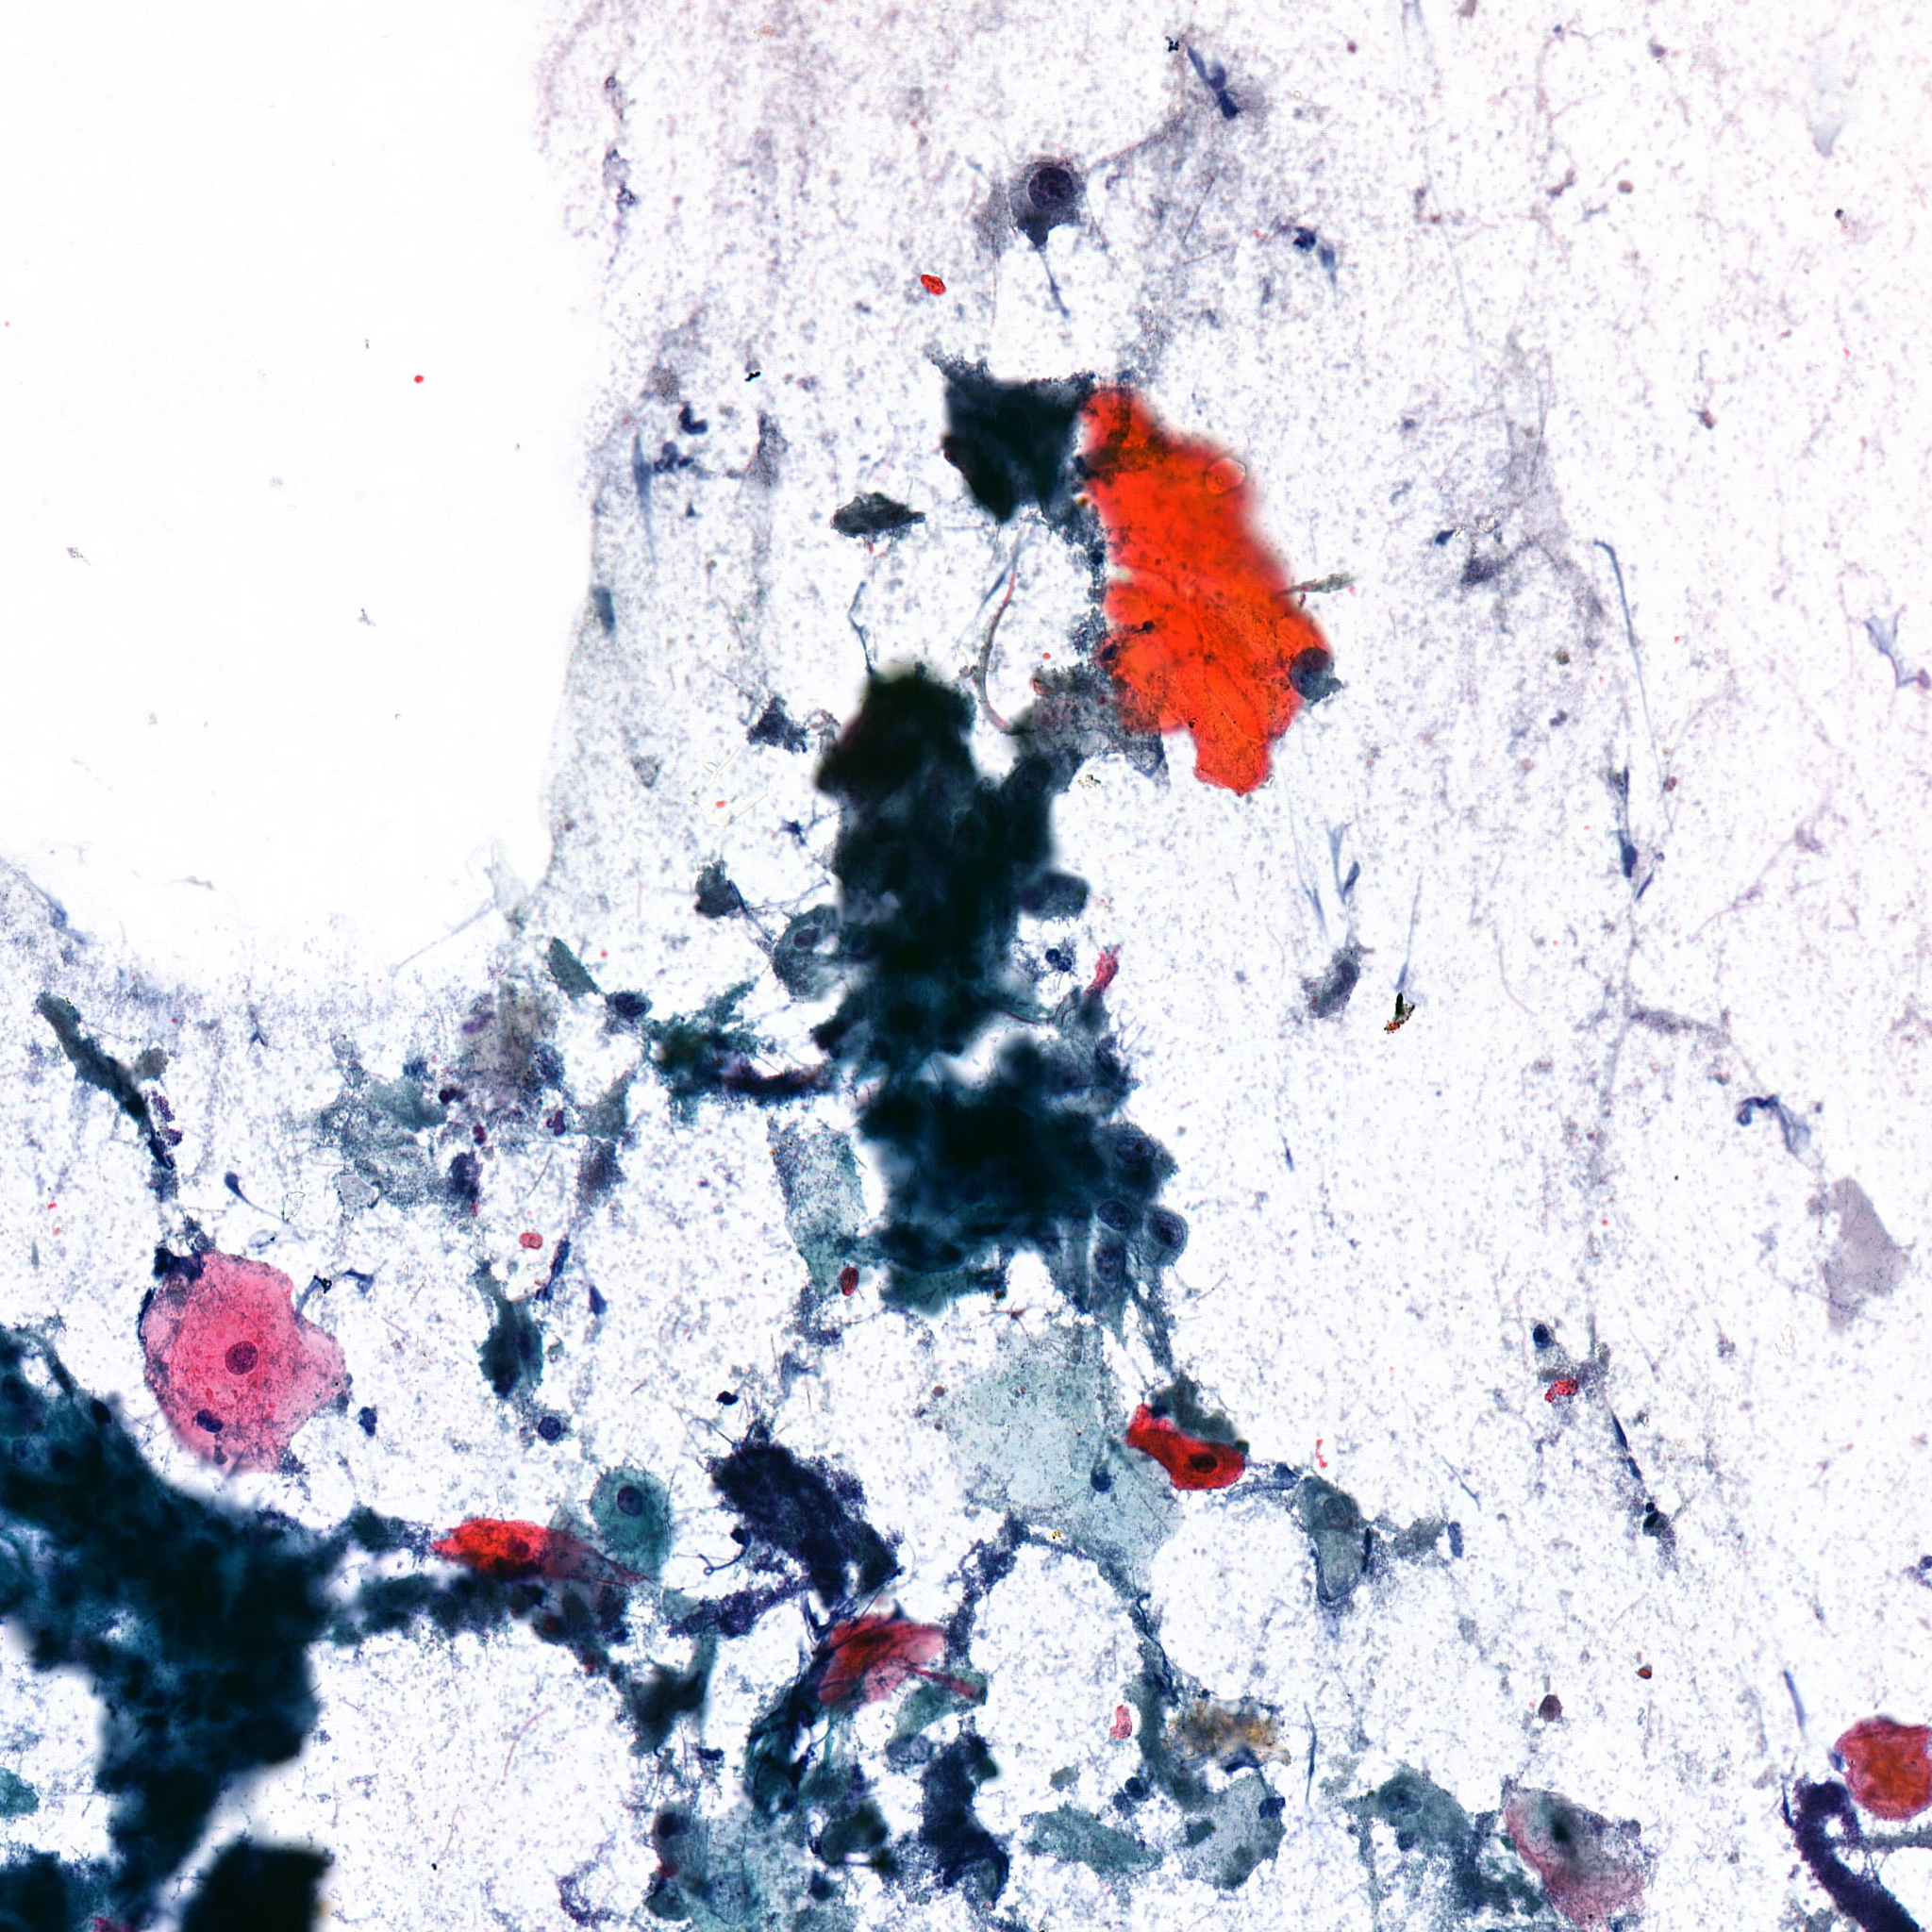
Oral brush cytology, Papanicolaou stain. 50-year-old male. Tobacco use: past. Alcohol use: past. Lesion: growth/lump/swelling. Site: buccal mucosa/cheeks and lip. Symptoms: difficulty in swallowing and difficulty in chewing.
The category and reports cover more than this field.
The sample was graded category IV on a scale from I to IV: malignant cells with marked atypia.
Original report on the patient: Squamous cell carcinoma.
Later read of this slide: Many malignant cells clusters but obscured; SCC.
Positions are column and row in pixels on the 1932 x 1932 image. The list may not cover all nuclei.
Nuclei: column 1114, row 1216; column 1166, row 1229; column 920, row 1248; column 1110, row 1260; column 241, row 1357; column 631, row 1500; column 1335, row 1516; column 1402, row 1802